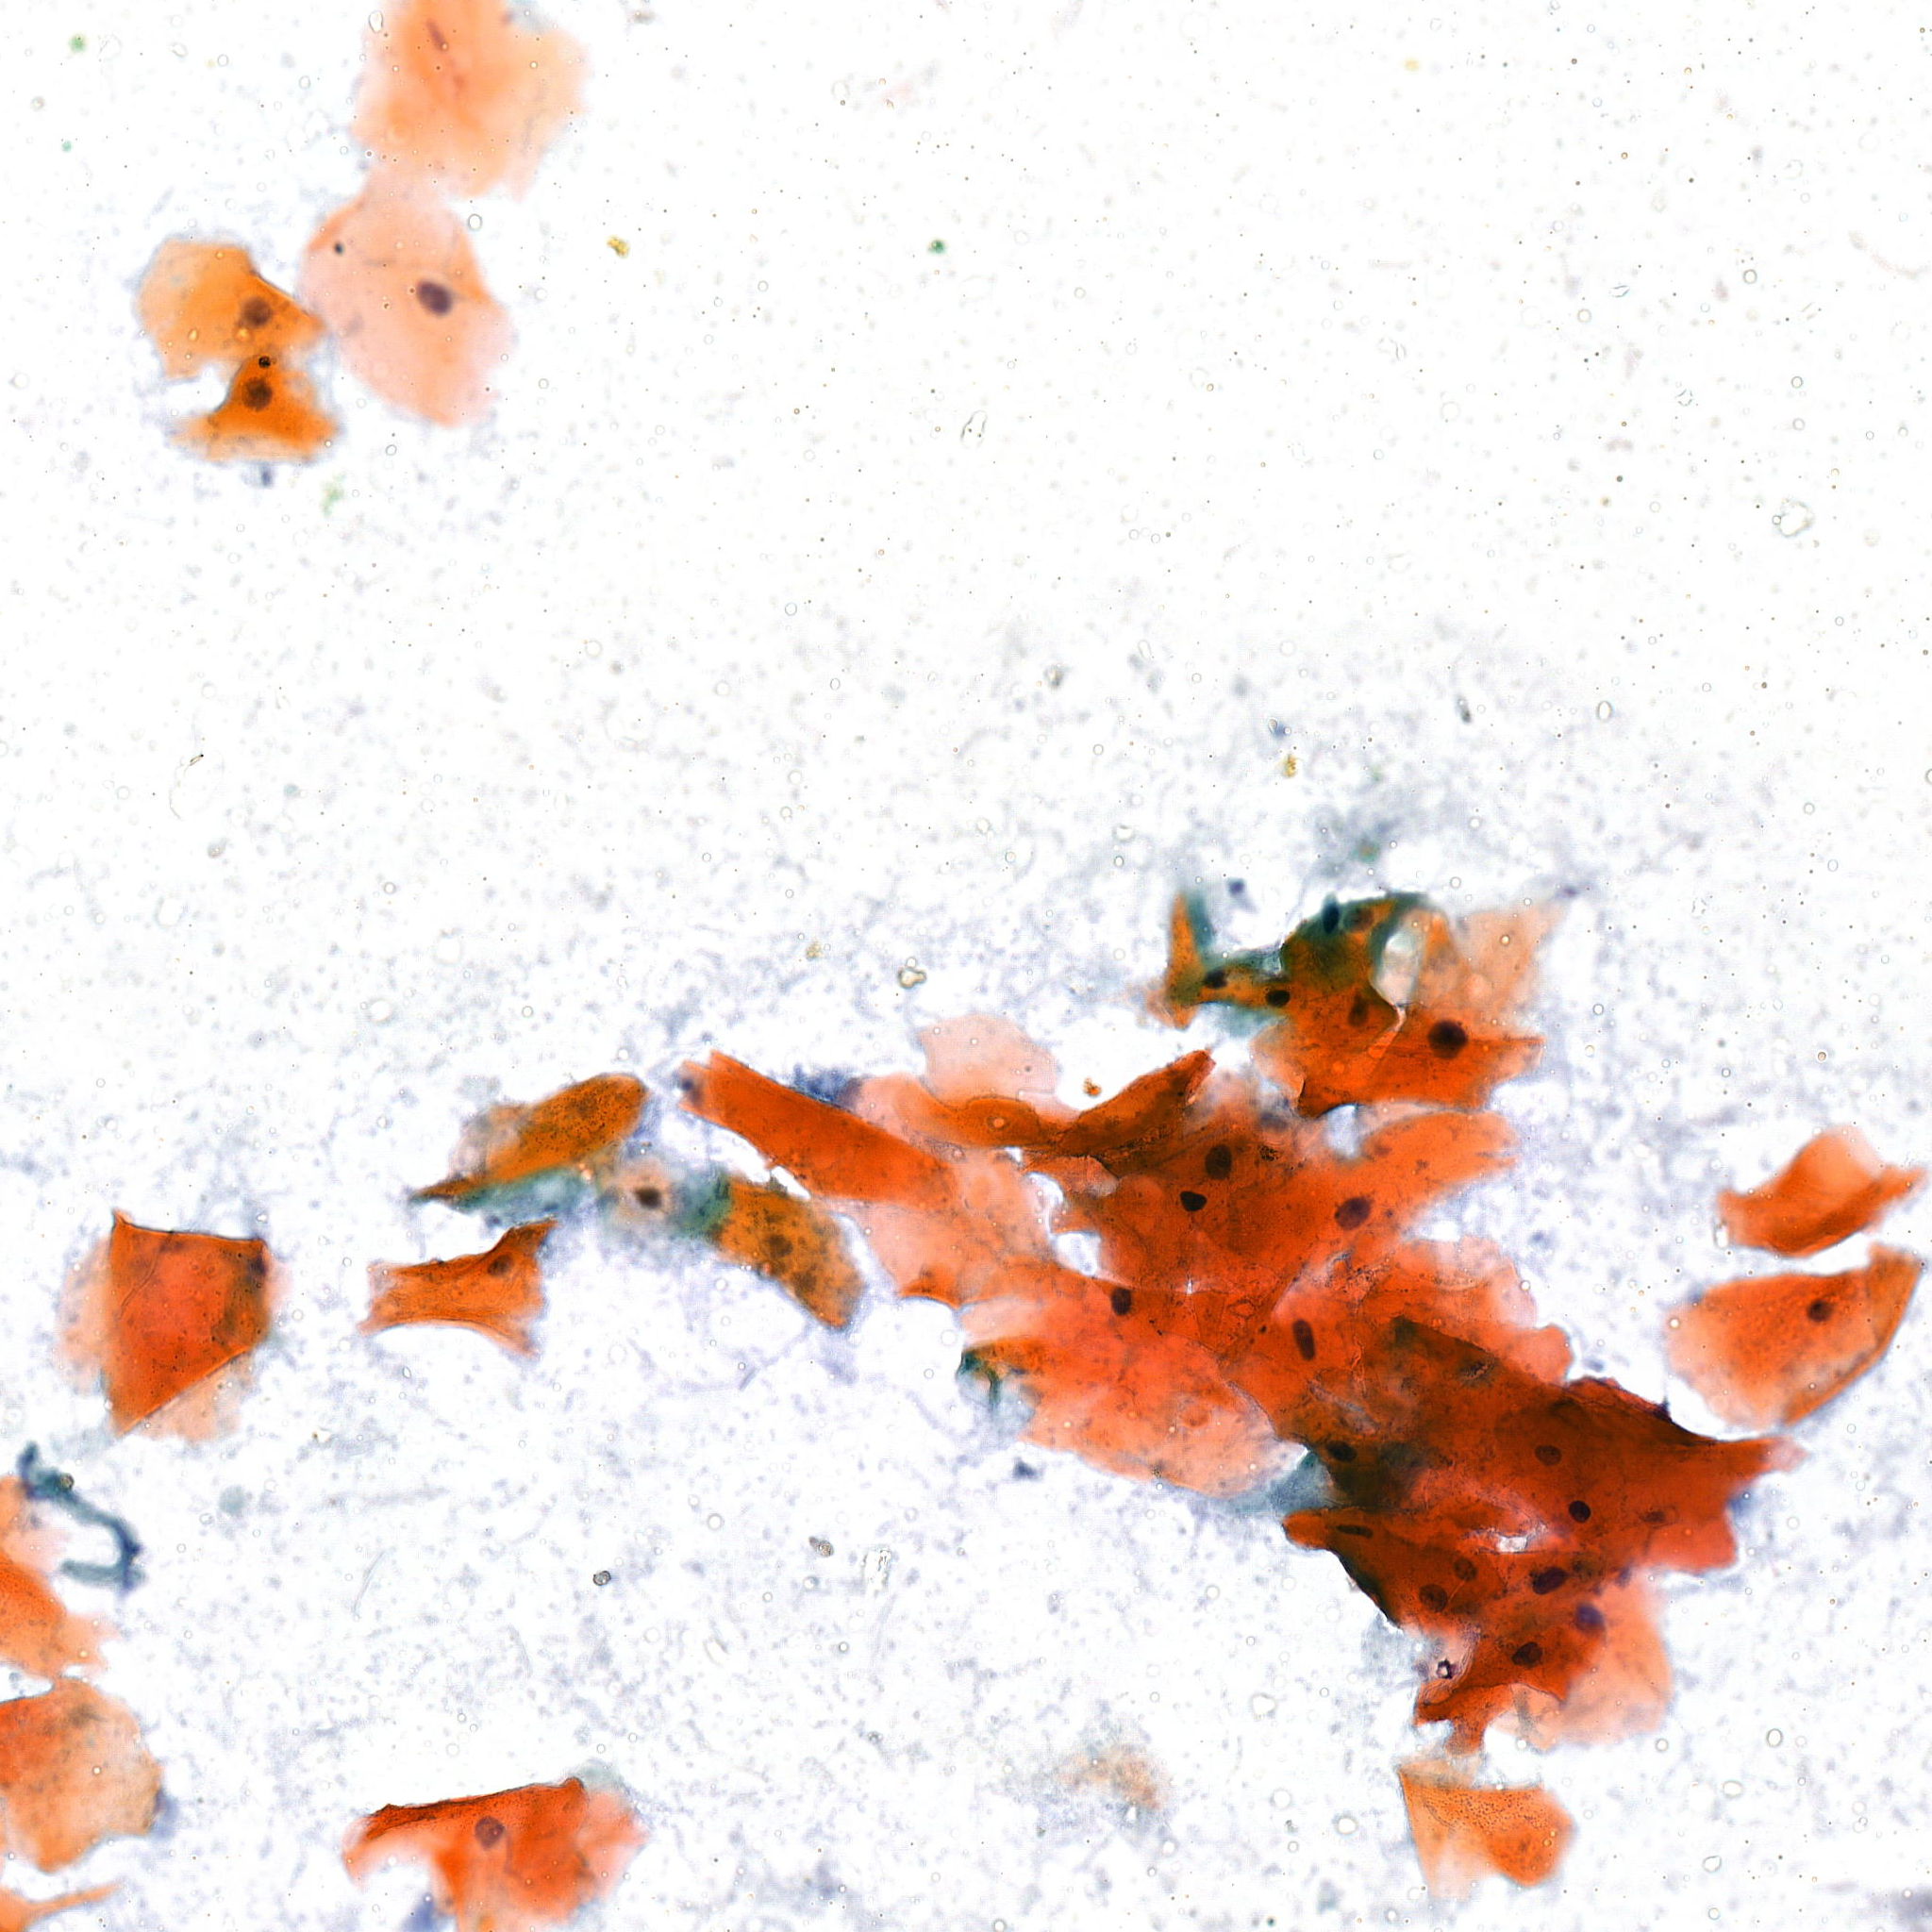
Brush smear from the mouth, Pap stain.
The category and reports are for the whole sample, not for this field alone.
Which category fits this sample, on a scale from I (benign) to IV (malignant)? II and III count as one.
Category I: normal or benign squamous epithelial cells, no cytological atypia.
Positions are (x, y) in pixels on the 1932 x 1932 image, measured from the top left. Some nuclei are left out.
Nuclei: (434, 298); (257, 311); (255, 394); (1358, 921); (1277, 999); (1358, 1012); (1448, 1035); (1218, 1162); (1193, 1201); (1353, 1213); (781, 1246); (501, 1264); (1121, 1302); (1820, 1311); (1304, 1340); (1341, 1451); (1548, 1455); (1580, 1511); (1465, 1570); (1550, 1581); (1432, 1599); (1525, 1653); (490, 1833)
Patient's initial cytology report: Normal.
Review of this slide: NILM.